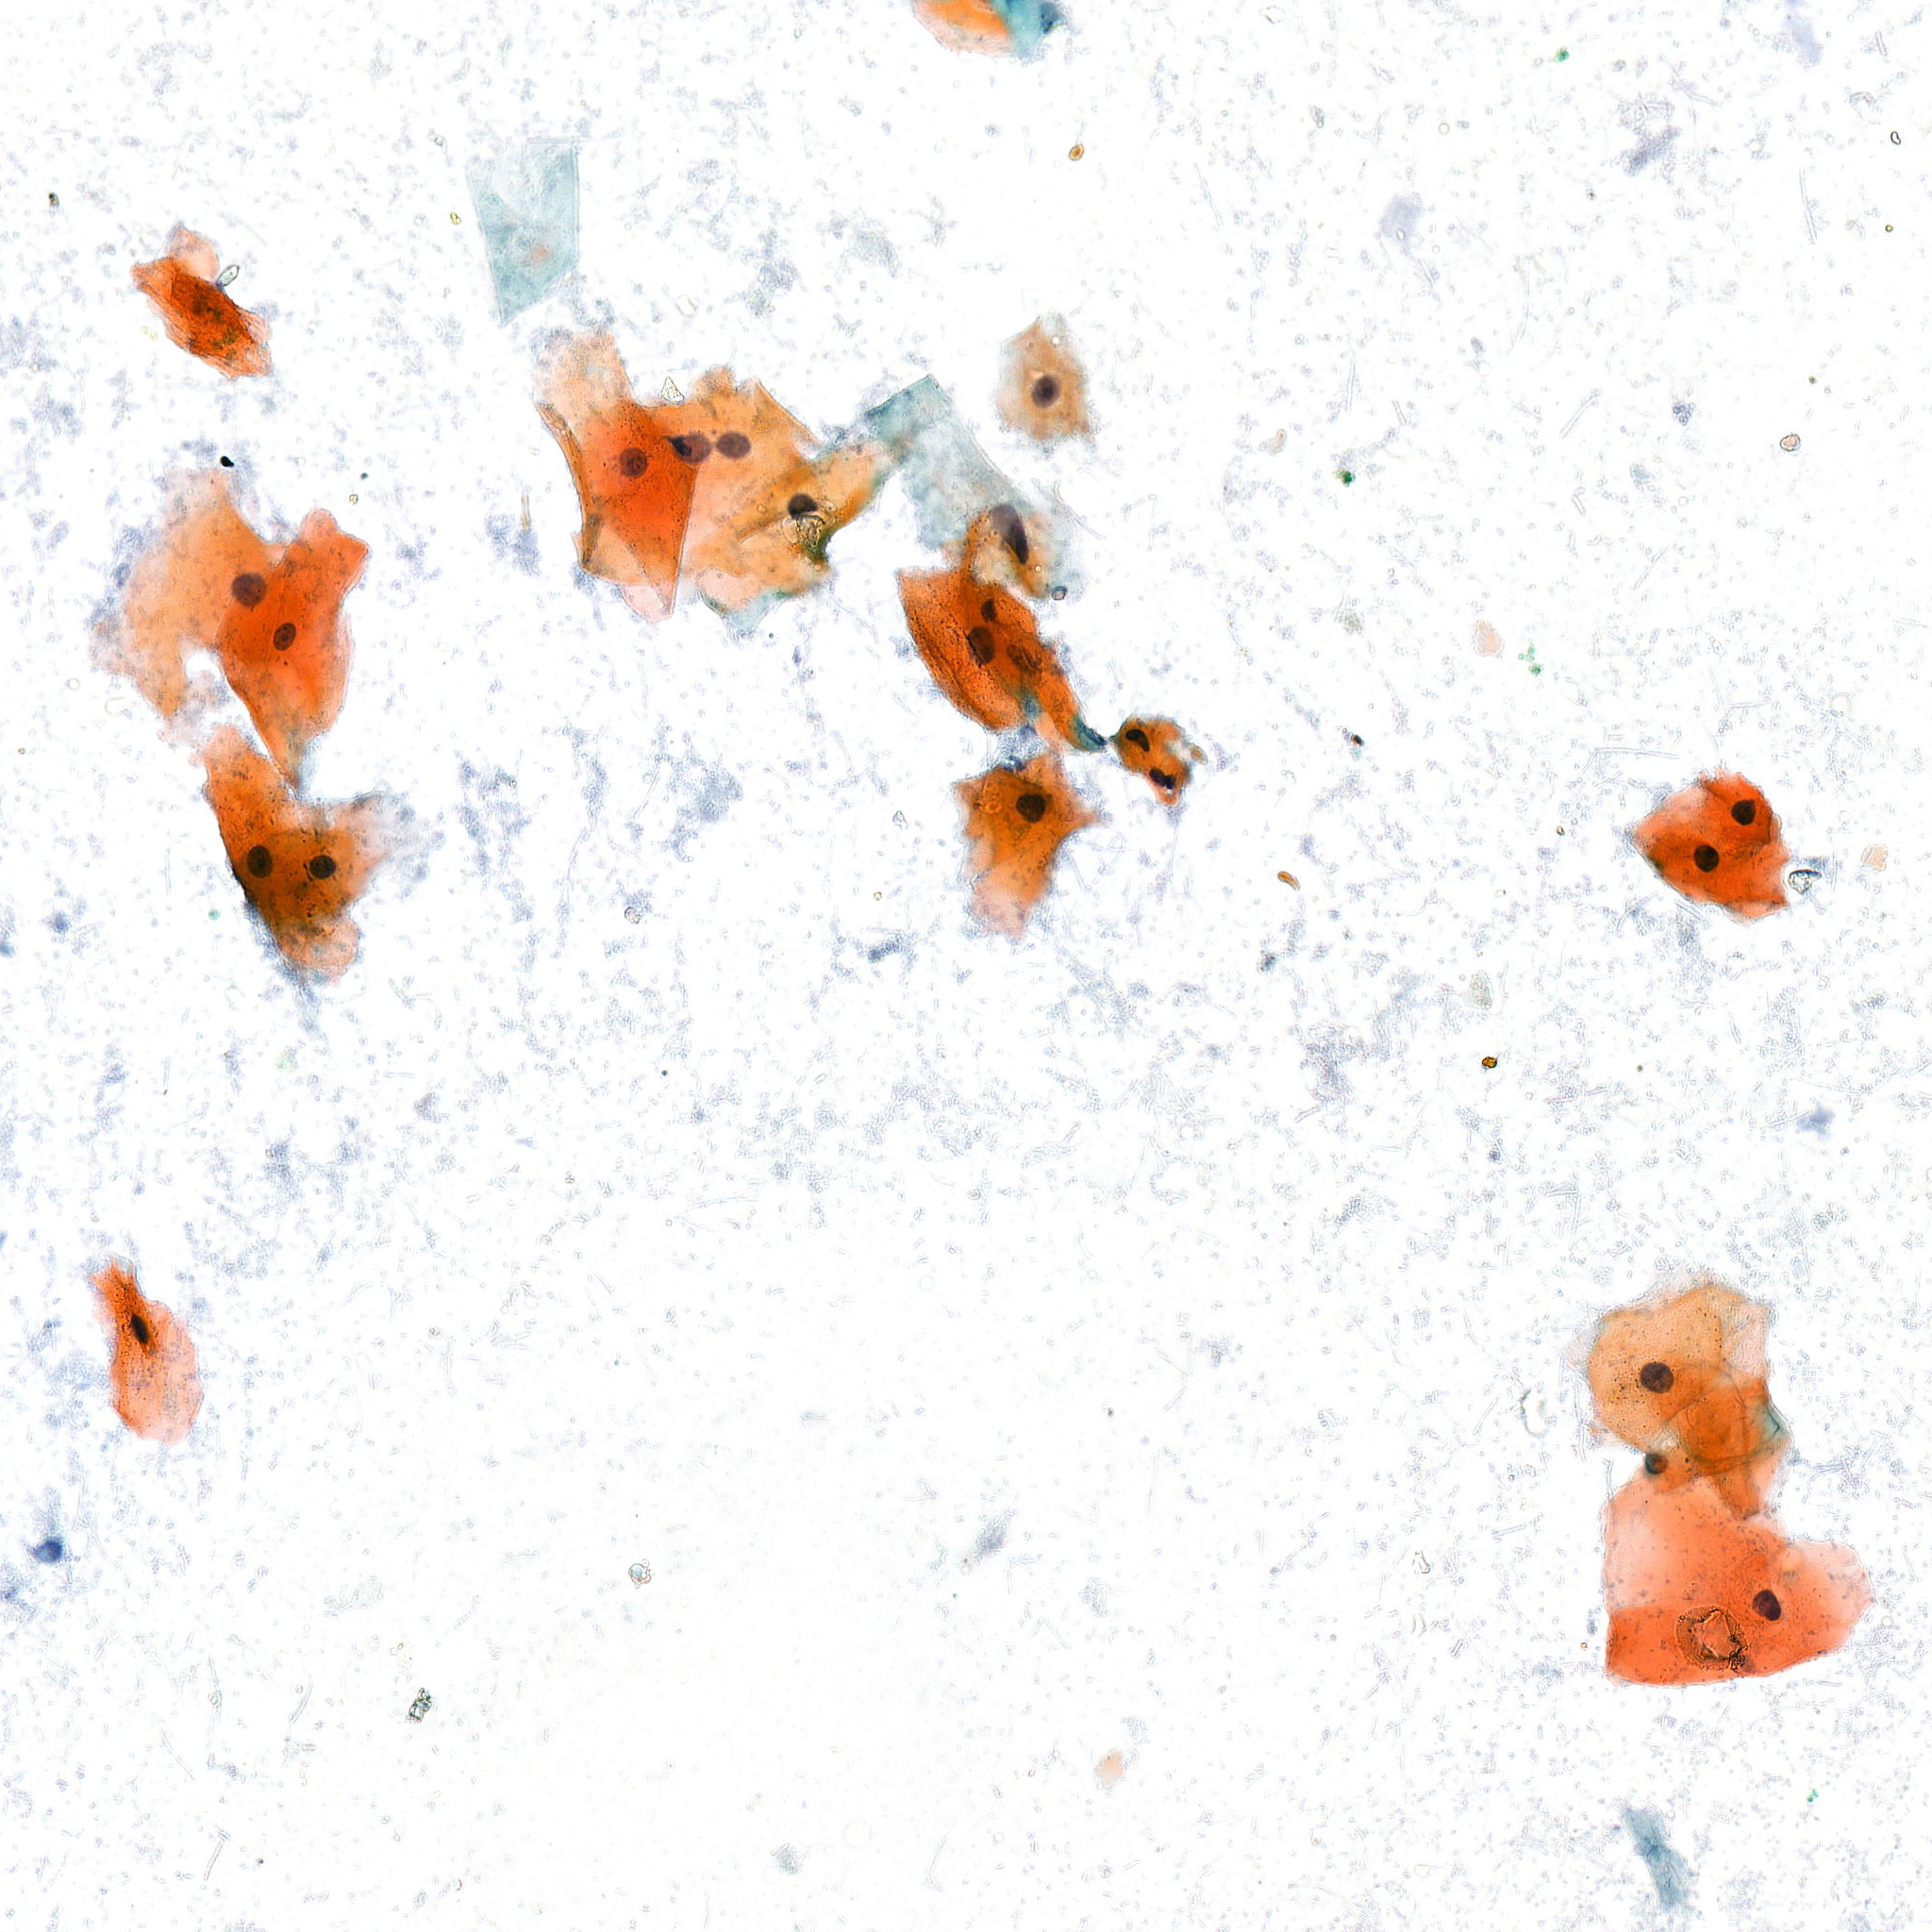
Brush smear from the mouth, Pap stain.
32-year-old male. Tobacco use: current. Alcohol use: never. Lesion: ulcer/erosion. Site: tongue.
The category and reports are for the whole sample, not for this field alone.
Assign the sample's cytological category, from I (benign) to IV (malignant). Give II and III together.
Category I: benign squamous cells without atypia.
Original report on the patient: Normal.
Later read of this slide: NILM.
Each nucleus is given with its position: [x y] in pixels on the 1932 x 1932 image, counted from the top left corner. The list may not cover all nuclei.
Nuclei: [1044 391]; [734 445]; [692 448]; [633 463]; [802 507]; [250 591]; [283 636]; [982 646]; [1030 808]; [1743 812]; [1706 858]; [260 862]; [323 866]; [140 1329]; [1657 1378]; [1766 1605]